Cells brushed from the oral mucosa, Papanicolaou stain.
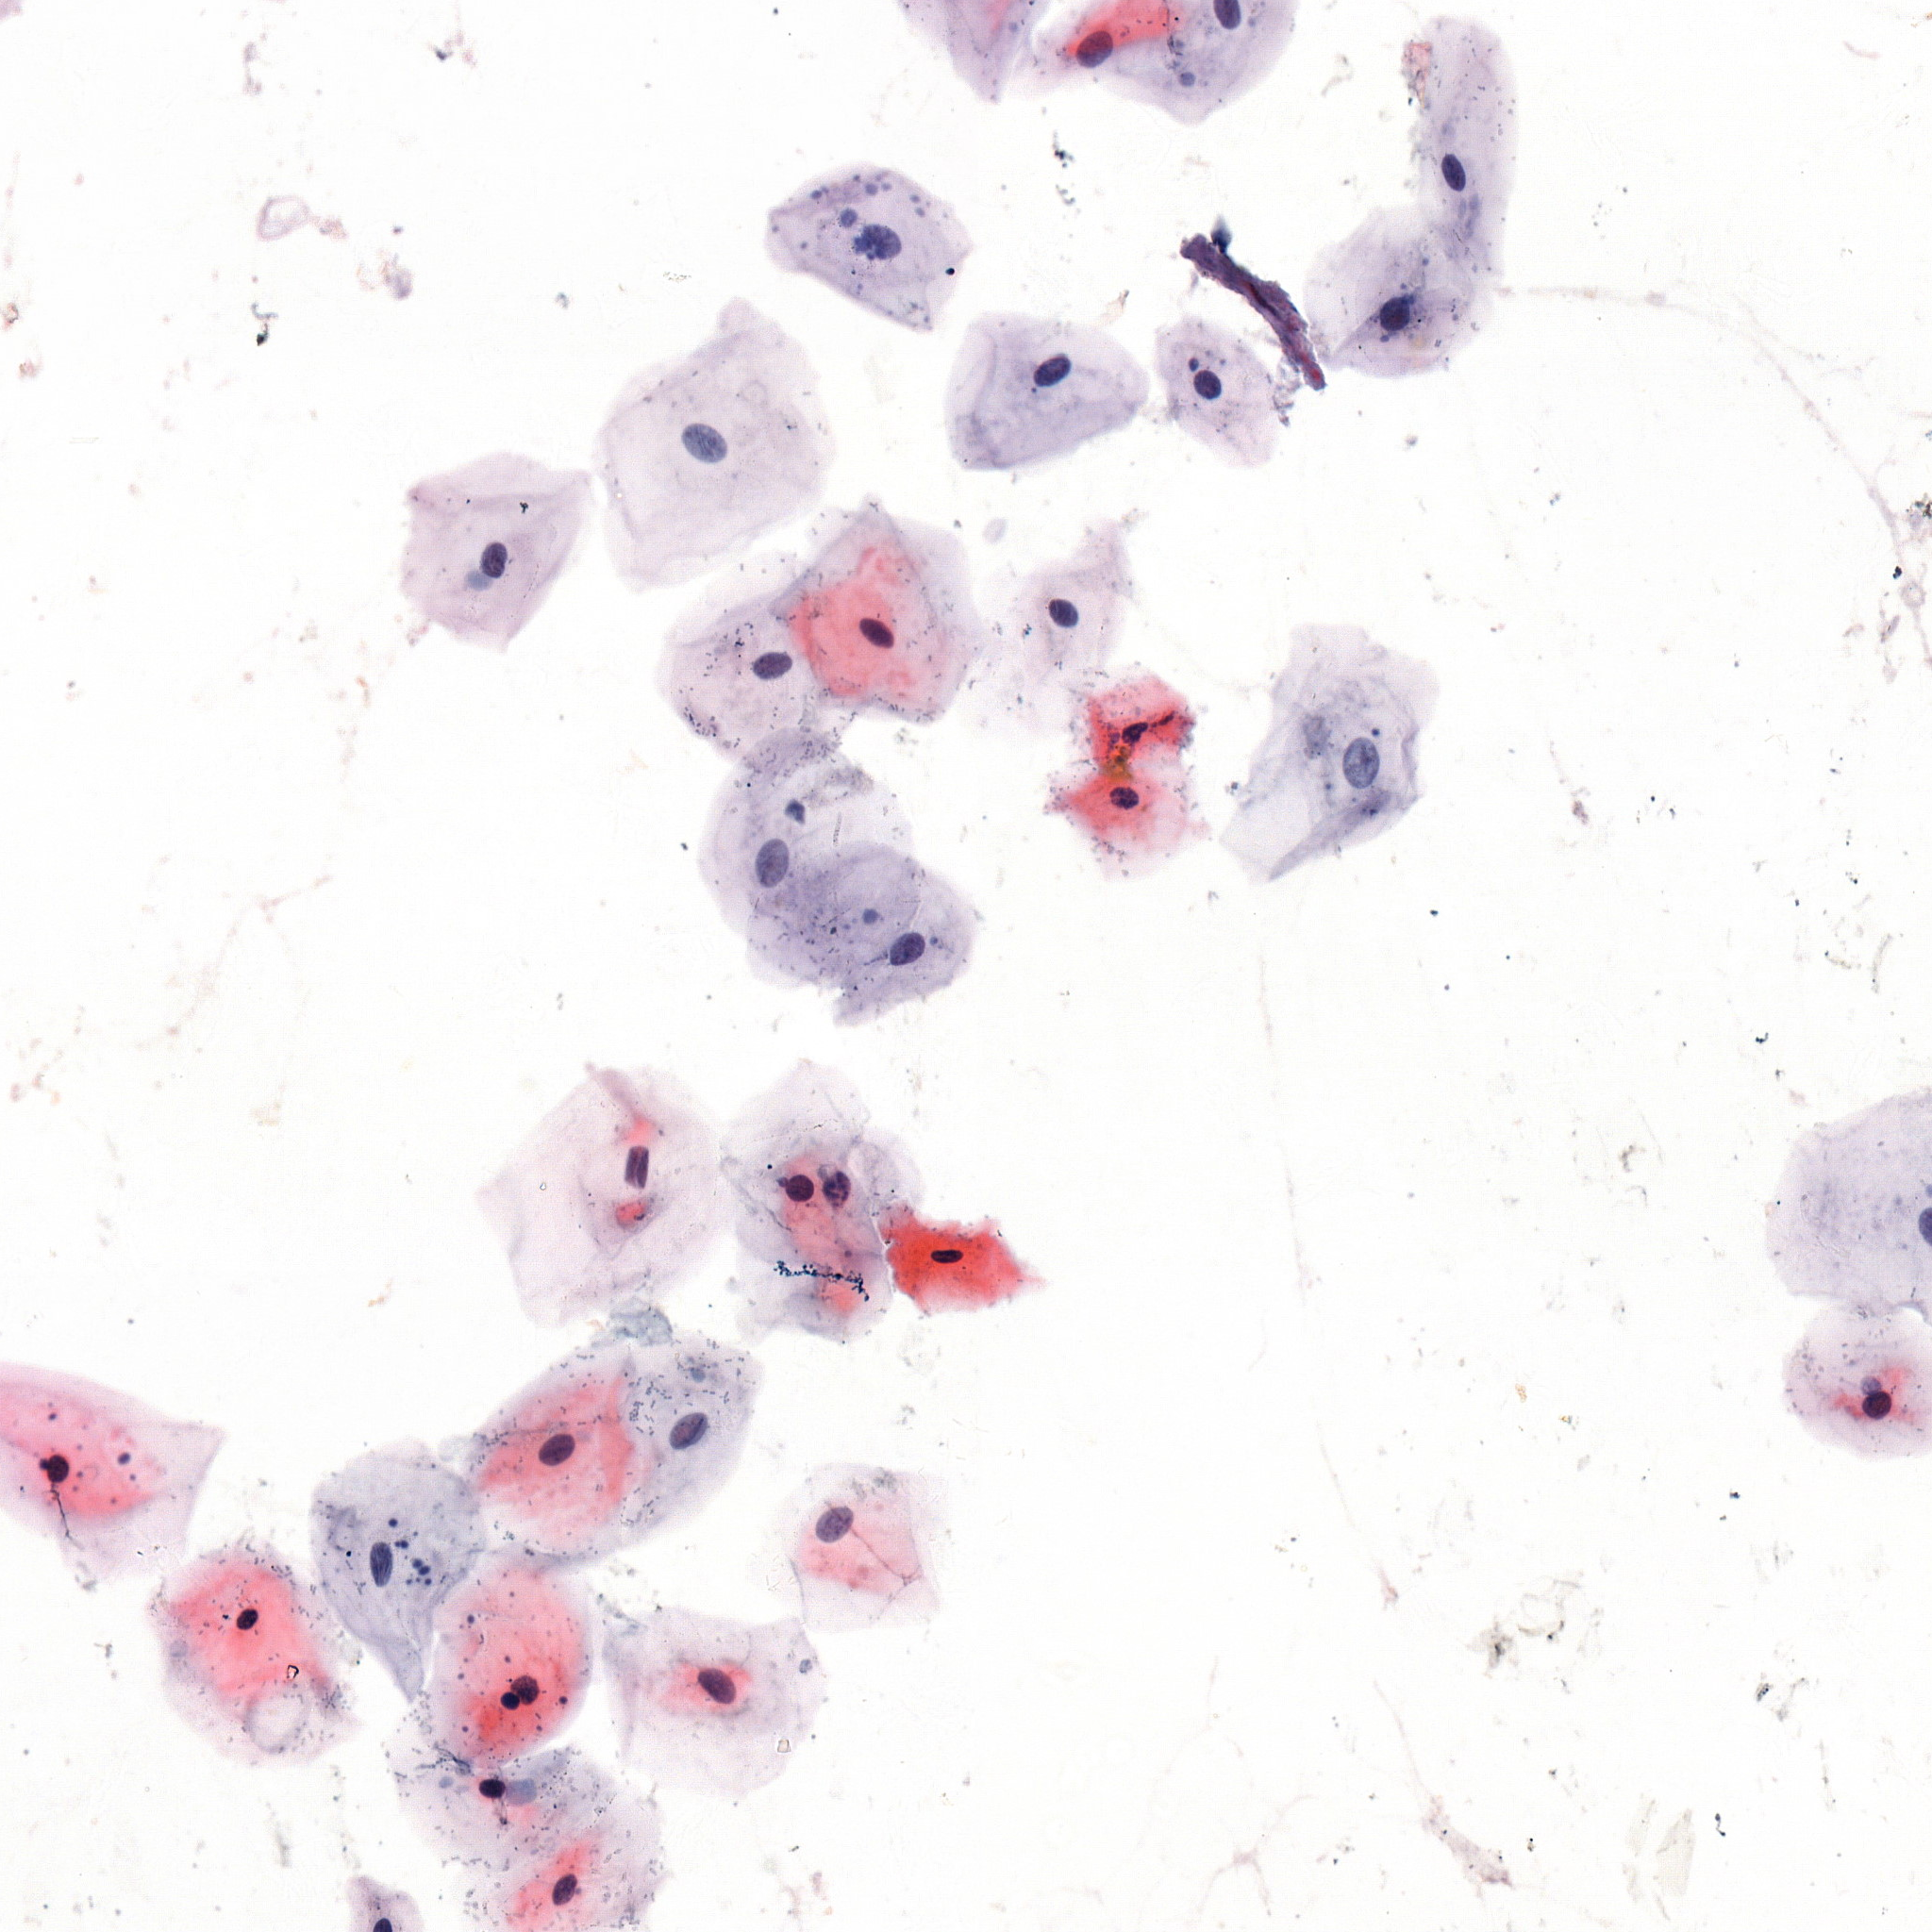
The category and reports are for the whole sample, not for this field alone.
Sample category I (scale I to IV): normal or benign squamous epithelial cells, no cytological atypia.
First report, for the patient: Superficial squamous epithelial cells in an amorphous background.
Second report, for this slide: Superficial cells in amorphous background, NILM.
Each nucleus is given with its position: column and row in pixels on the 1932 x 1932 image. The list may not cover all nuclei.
Nuclei: column 1228, row 15; column 1093, row 49; column 1453, row 172; column 876, row 241; column 1395, row 314; column 1053, row 370; column 1207, row 384; column 703, row 442; column 494, row 560; column 1063, row 613; column 876, row 633; column 772, row 666; column 1361, row 763; column 1124, row 797; column 772, row 862; column 905, row 948; column 636, row 1167; column 835, row 1187; column 798, row 1188; column 947, row 1256; column 1877, row 1403; column 688, row 1431; column 557, row 1449; column 58, row 1469; column 833, row 1524; column 381, row 1564; column 247, row 1619; column 718, row 1686; column 525, row 1690; column 492, row 1789; column 566, row 1890